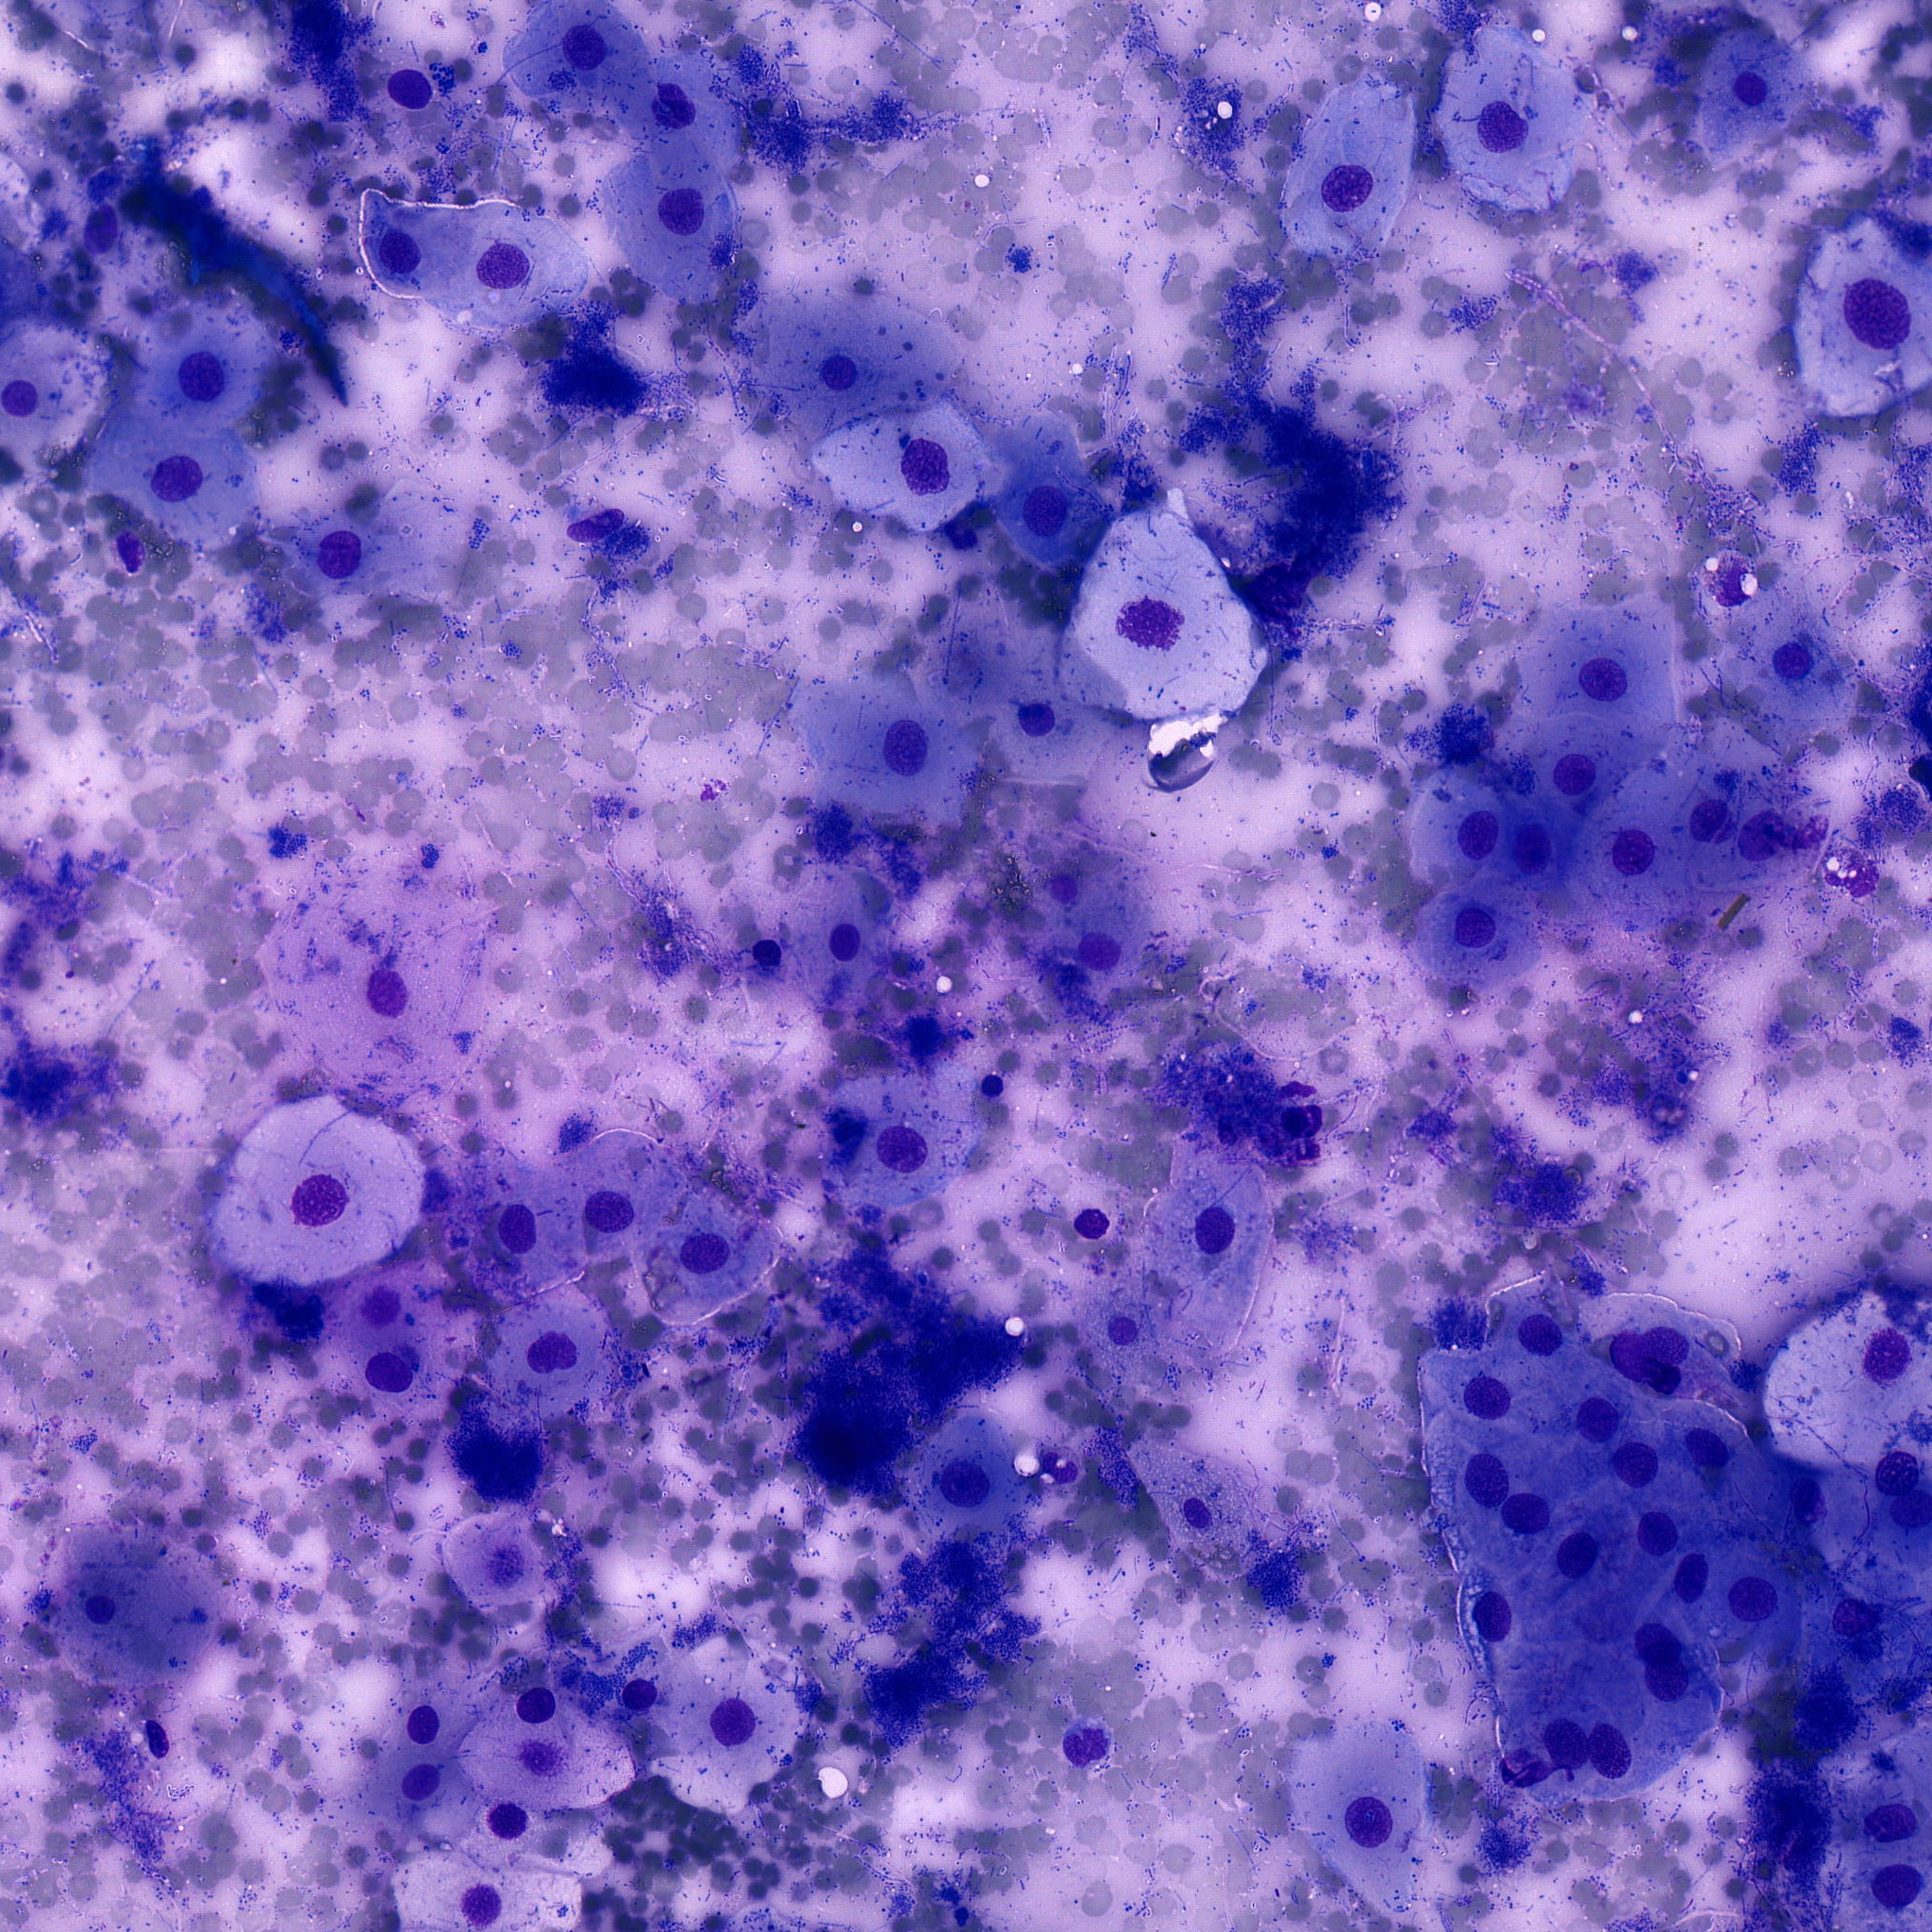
Brush smear from the mouth, May-Grünwald-Giemsa stain.
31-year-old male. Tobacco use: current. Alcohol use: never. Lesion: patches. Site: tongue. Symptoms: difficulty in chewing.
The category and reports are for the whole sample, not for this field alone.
Sample category I (scale I to IV): benign squamous cells without atypia.
First report, for the patient: Normal.
Second report, for this slide: NILM (glandular cells).
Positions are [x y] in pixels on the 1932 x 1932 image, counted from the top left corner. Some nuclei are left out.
Nuclei: [584 47]; [1749 88]; [673 105]; [1501 126]; [1346 188]; [680 211]; [398 252]; [502 266]; [1876 313]; [838 372]; [200 376]; [18 398]; [924 466]; [176 477]; [1044 510]; [340 555]; [1149 624]; [1790 659]; [1601 679]; [1035 718]; [904 747]; [1573 773]; [1708 819]; [1476 835]; [1531 847]; [1632 851]; [1062 887]; [1474 926]; [844 942]; [1098 951]; [386 990]; [901 1148]; [318 1199]; [606 1211]; [1214 1230]; [515 1230]; [702 1252]; [1123 1330]; [1539 1333]; [1668 1346]; [551 1351]; [1886 1354]; [1631 1356]; [389 1372]; [1486 1397]; [1597 1419]; [1705 1449]; [1632 1464]; [1896 1473]; [1486 1481]; [962 1482]; [1809 1501]; [1909 1508]; [1523 1512]; [1198 1513]; [1657 1532]; [1577 1554]; [1690 1576]; [1752 1599]; [100 1610]; [1491 1615]; [1855 1617]; [1660 1661]; [639 1693]; [535 1704]; [731 1722]; [425 1725]; [1565 1744]; [1610 1750]; [421 1781]; [509 1820]; [1367 1821]; [1890 1822]; [1896 1886]; [478 1906]